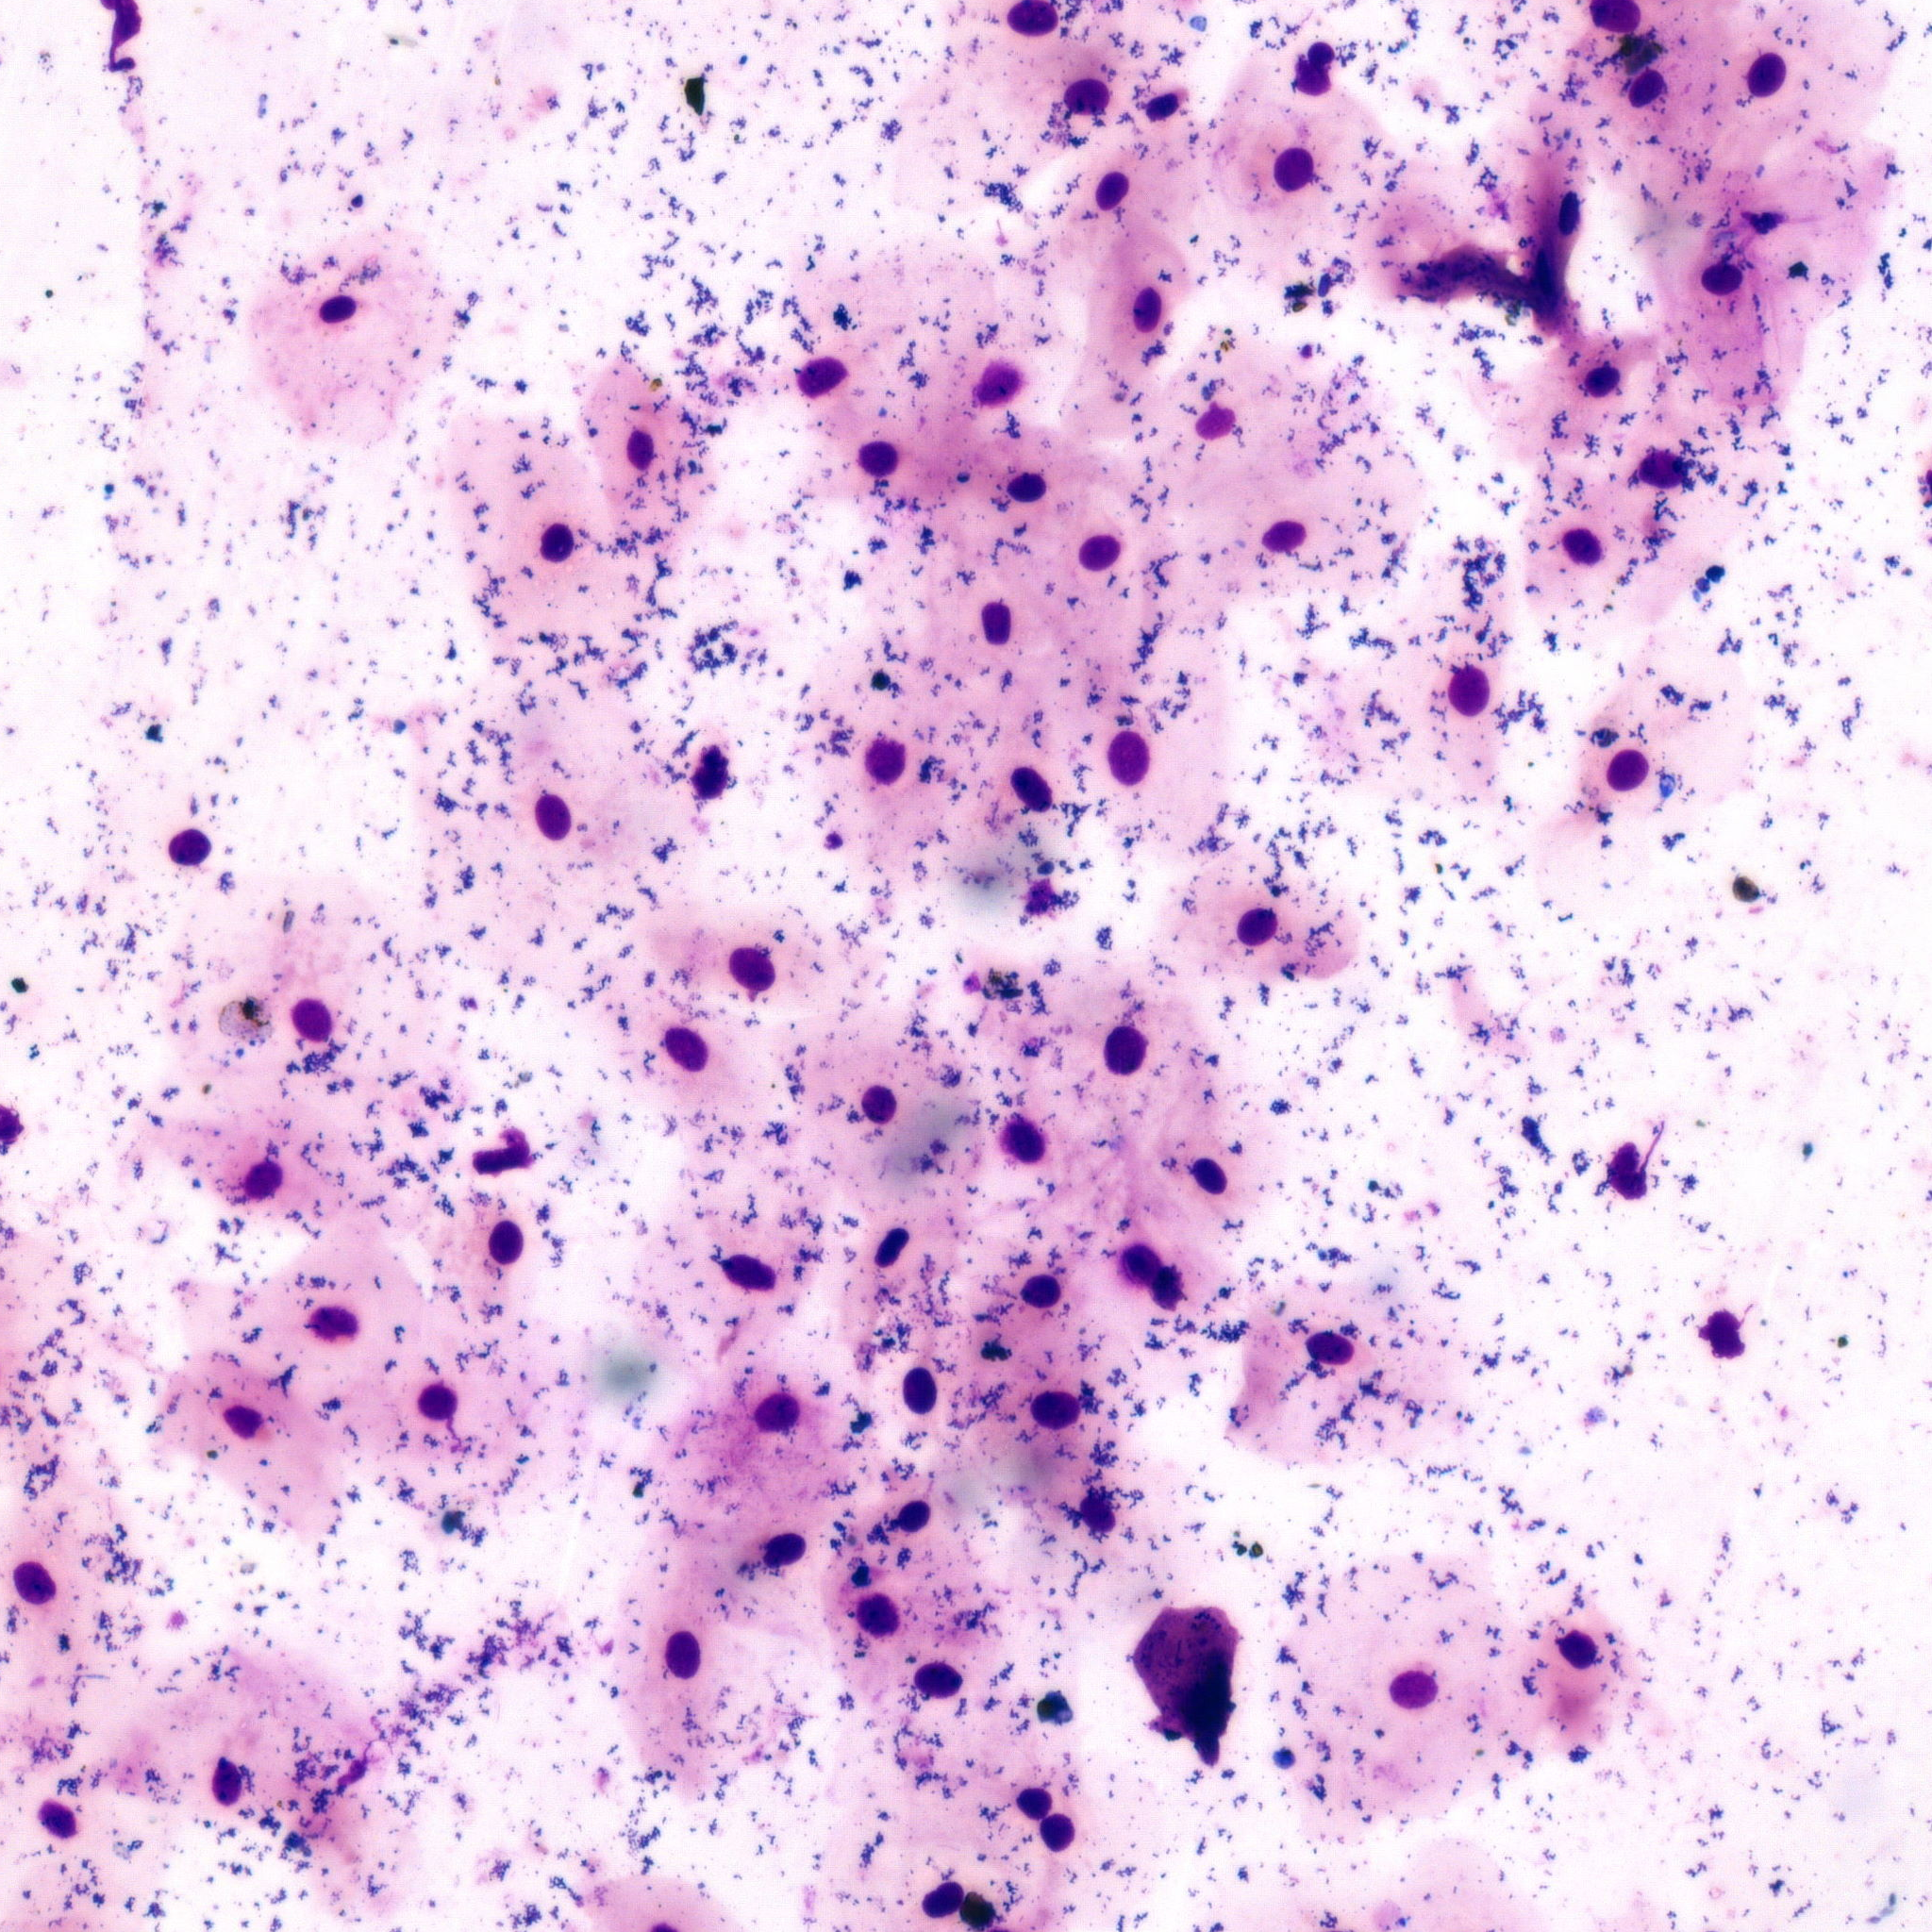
Brush smear from the mouth, MGG stain.
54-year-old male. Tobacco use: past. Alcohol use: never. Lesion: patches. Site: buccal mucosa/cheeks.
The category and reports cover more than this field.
The sample was graded category I on a scale from I to IV: normal or benign squamous epithelial cells, no cytological atypia.
Original report on the patient: Normal.
Later read of this slide: Normal.
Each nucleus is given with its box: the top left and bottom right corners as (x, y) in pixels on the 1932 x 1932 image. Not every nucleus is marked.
Nuclei: (1589, 0), (1641, 35); (1006, 0), (1058, 37); (1310, 42), (1333, 65); (1745, 52), (1787, 97); (1296, 61), (1330, 95); (1625, 67), (1666, 107); (1062, 78), (1108, 115); (1273, 146), (1315, 192); (1094, 171), (1129, 209); (1701, 257), (1742, 295); (318, 293), (357, 324); (1131, 286), (1163, 332); (794, 356), (847, 398); (1581, 361), (1621, 397); (973, 360), (1024, 407); (1194, 403), (1237, 441); (625, 428), (656, 471); (858, 441), (898, 480); (1634, 448), (1688, 490); (1007, 472), (1046, 502); (1261, 519), (1307, 553); (540, 523), (576, 562); (1559, 527), (1603, 566); (1077, 534), (1122, 571); (980, 600), (1012, 644); (1445, 664), (1491, 716); (1107, 729), (1150, 785); (863, 736), (907, 784); (1607, 749), (1648, 792); (1010, 766), (1052, 810); (534, 791), (572, 840); (1236, 906), (1277, 948); (728, 946), (775, 996); (290, 998), (334, 1043); (661, 1025), (708, 1072); (1103, 1024), (1147, 1074); (859, 1084), (897, 1124); (999, 1113), (1046, 1163); (1189, 1158), (1227, 1194); (239, 1156), (283, 1200); (487, 1219), (524, 1267); (874, 1227), (909, 1267); (1120, 1244), (1158, 1283); (719, 1253), (776, 1291); (1149, 1264), (1184, 1309); (1019, 1274), (1060, 1308); (306, 1305), (358, 1341); (1306, 1332), (1355, 1365); (901, 1366), (938, 1414); (417, 1380), (458, 1424); (1030, 1390), (1080, 1429); (752, 1391), (800, 1433); (222, 1404), (265, 1439); (1080, 1493), (1116, 1534); (897, 1500), (930, 1533); (761, 1532), (806, 1571); (12, 1560), (56, 1605); (853, 1592), (899, 1638); (1556, 1630), (1598, 1669); (663, 1630), (701, 1679); (913, 1661), (962, 1699); (1389, 1672), (1438, 1709); (212, 1760), (241, 1807); (38, 1799), (77, 1839); (922, 1880), (965, 1918)